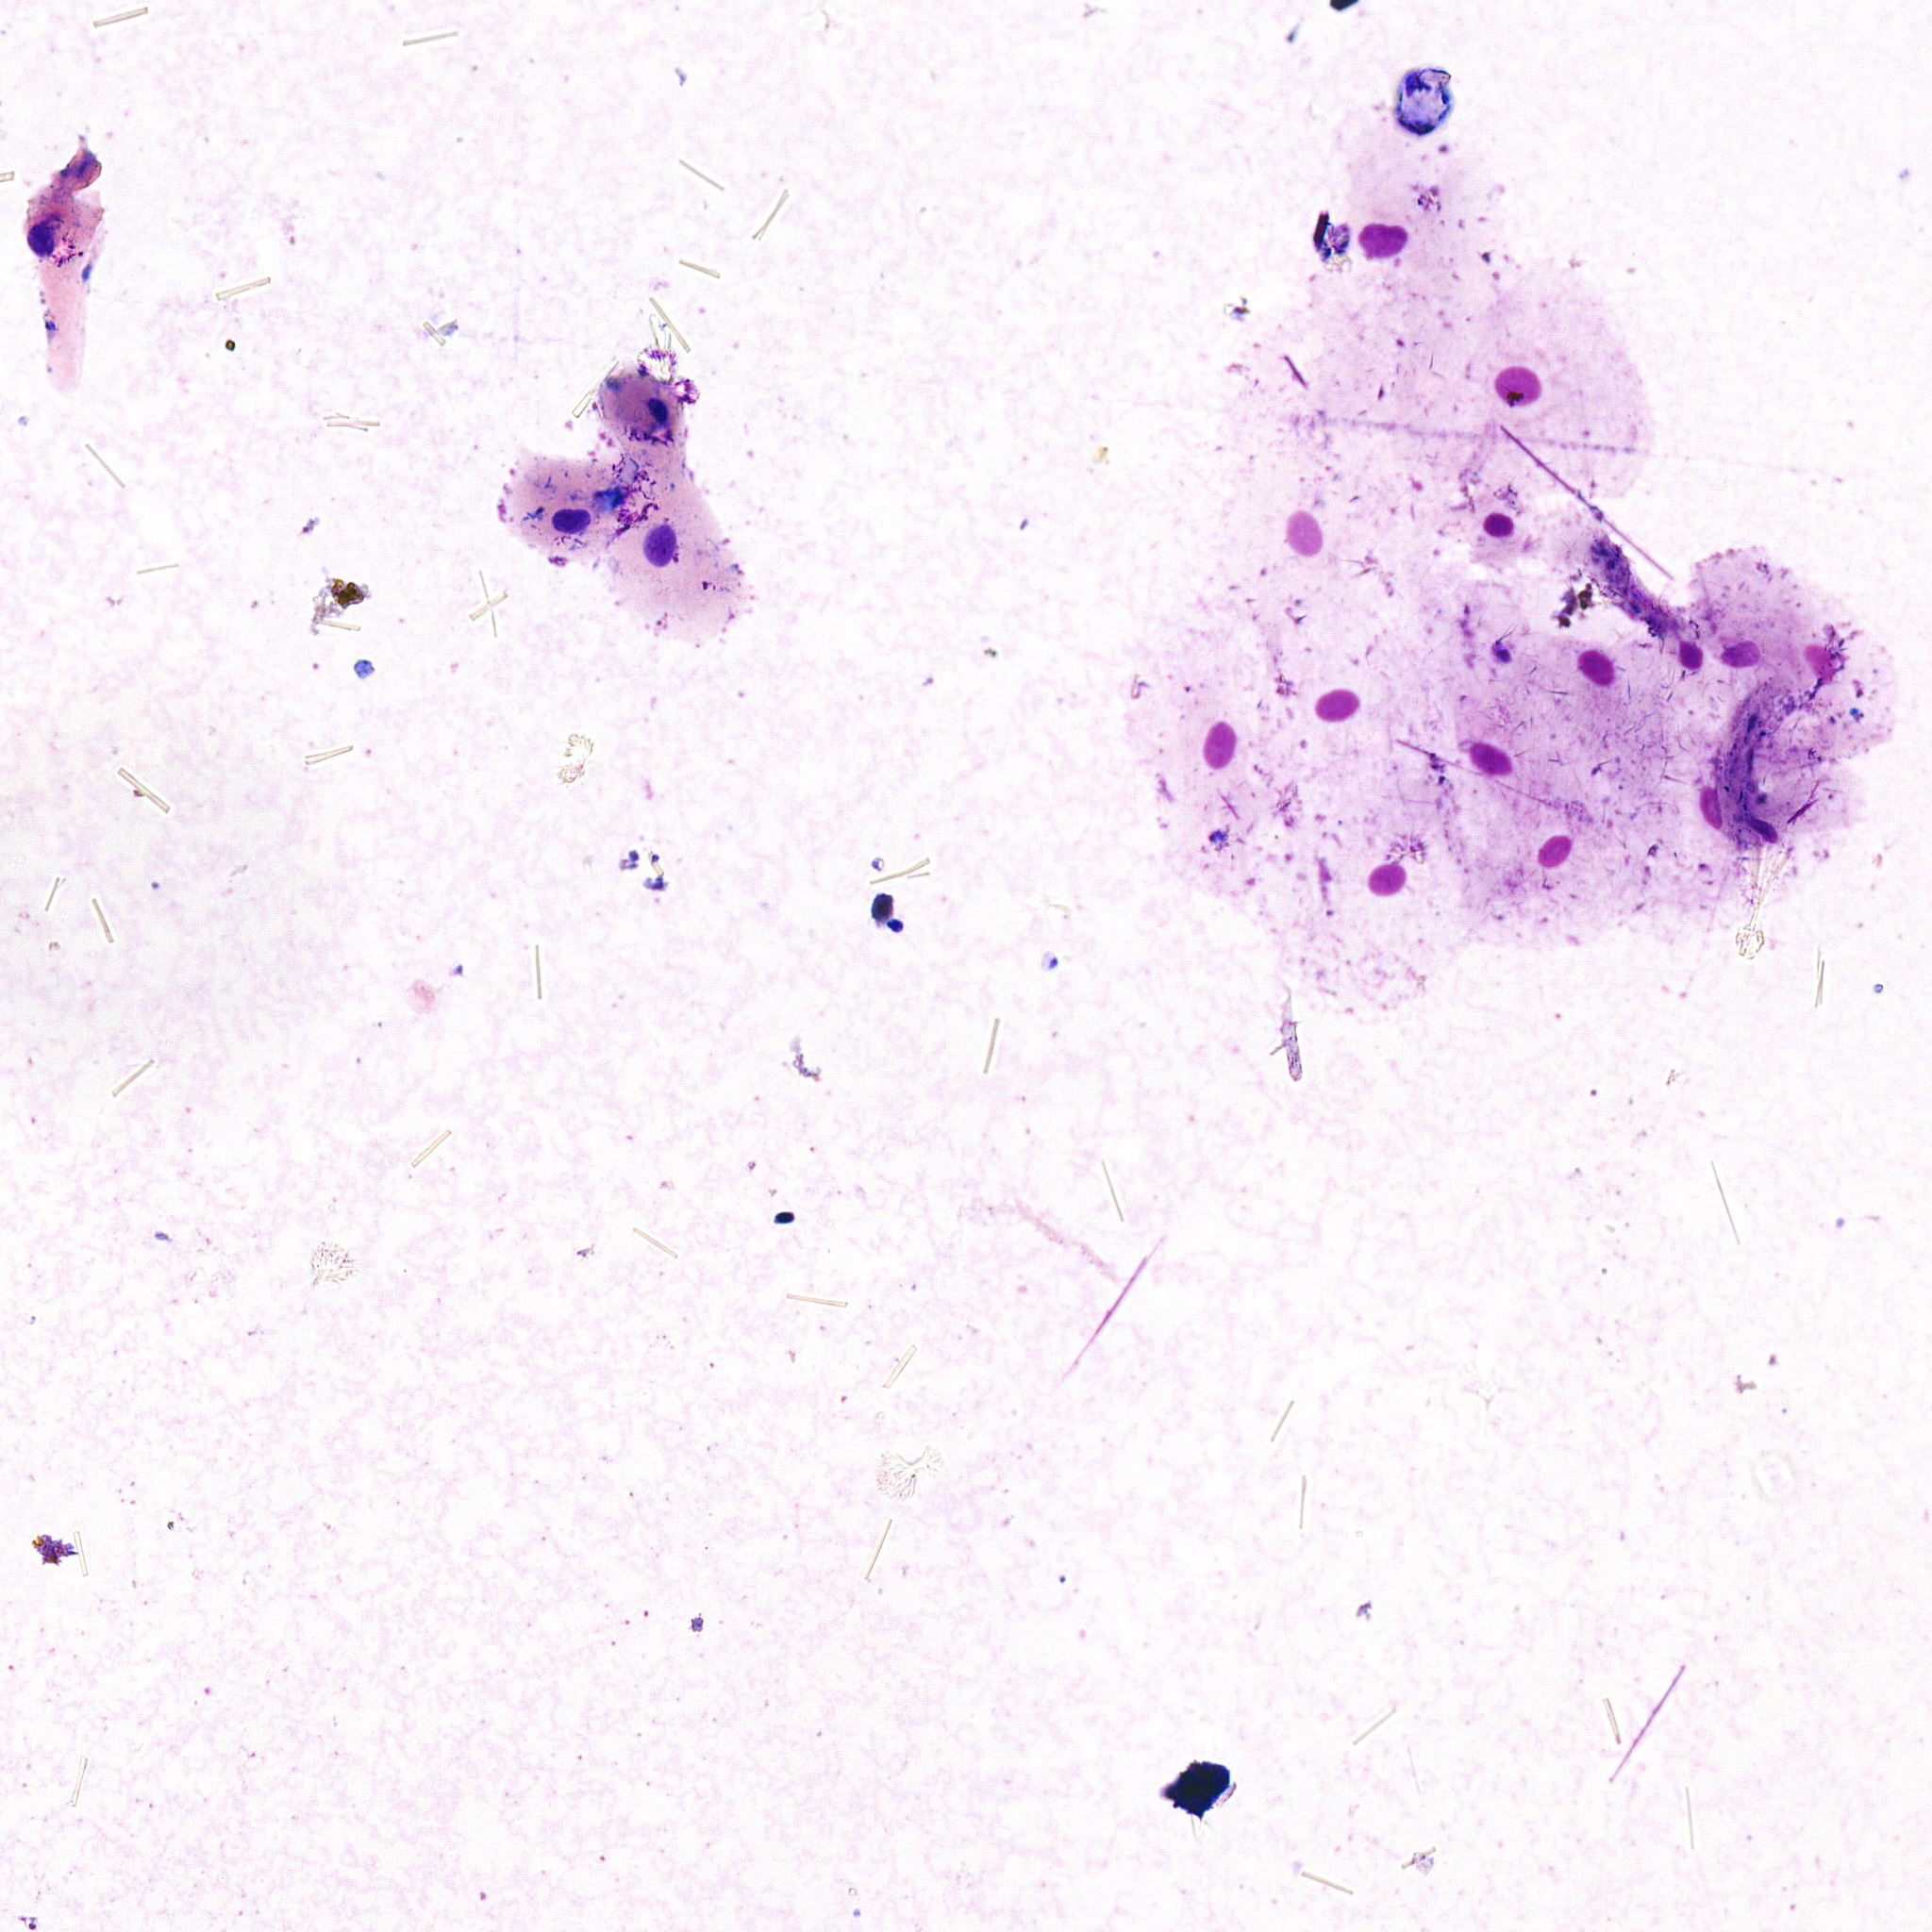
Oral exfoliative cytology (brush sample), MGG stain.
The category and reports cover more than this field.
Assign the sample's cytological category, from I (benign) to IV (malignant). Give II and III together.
Category I: normal or benign squamous epithelial cells, no cytological atypia.
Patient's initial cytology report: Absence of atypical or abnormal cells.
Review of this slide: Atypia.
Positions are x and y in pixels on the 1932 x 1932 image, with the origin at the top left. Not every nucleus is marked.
Nuclei: x=41, y=239; x=1384, y=241; x=1518, y=386; x=658, y=411; x=571, y=522; x=1499, y=525; x=1305, y=533; x=660, y=547; x=1741, y=655; x=1691, y=655; x=1820, y=665; x=1597, y=668; x=1337, y=706; x=1220, y=745; x=1491, y=760; x=1711, y=808; x=1762, y=830; x=1554, y=851; x=1388, y=881